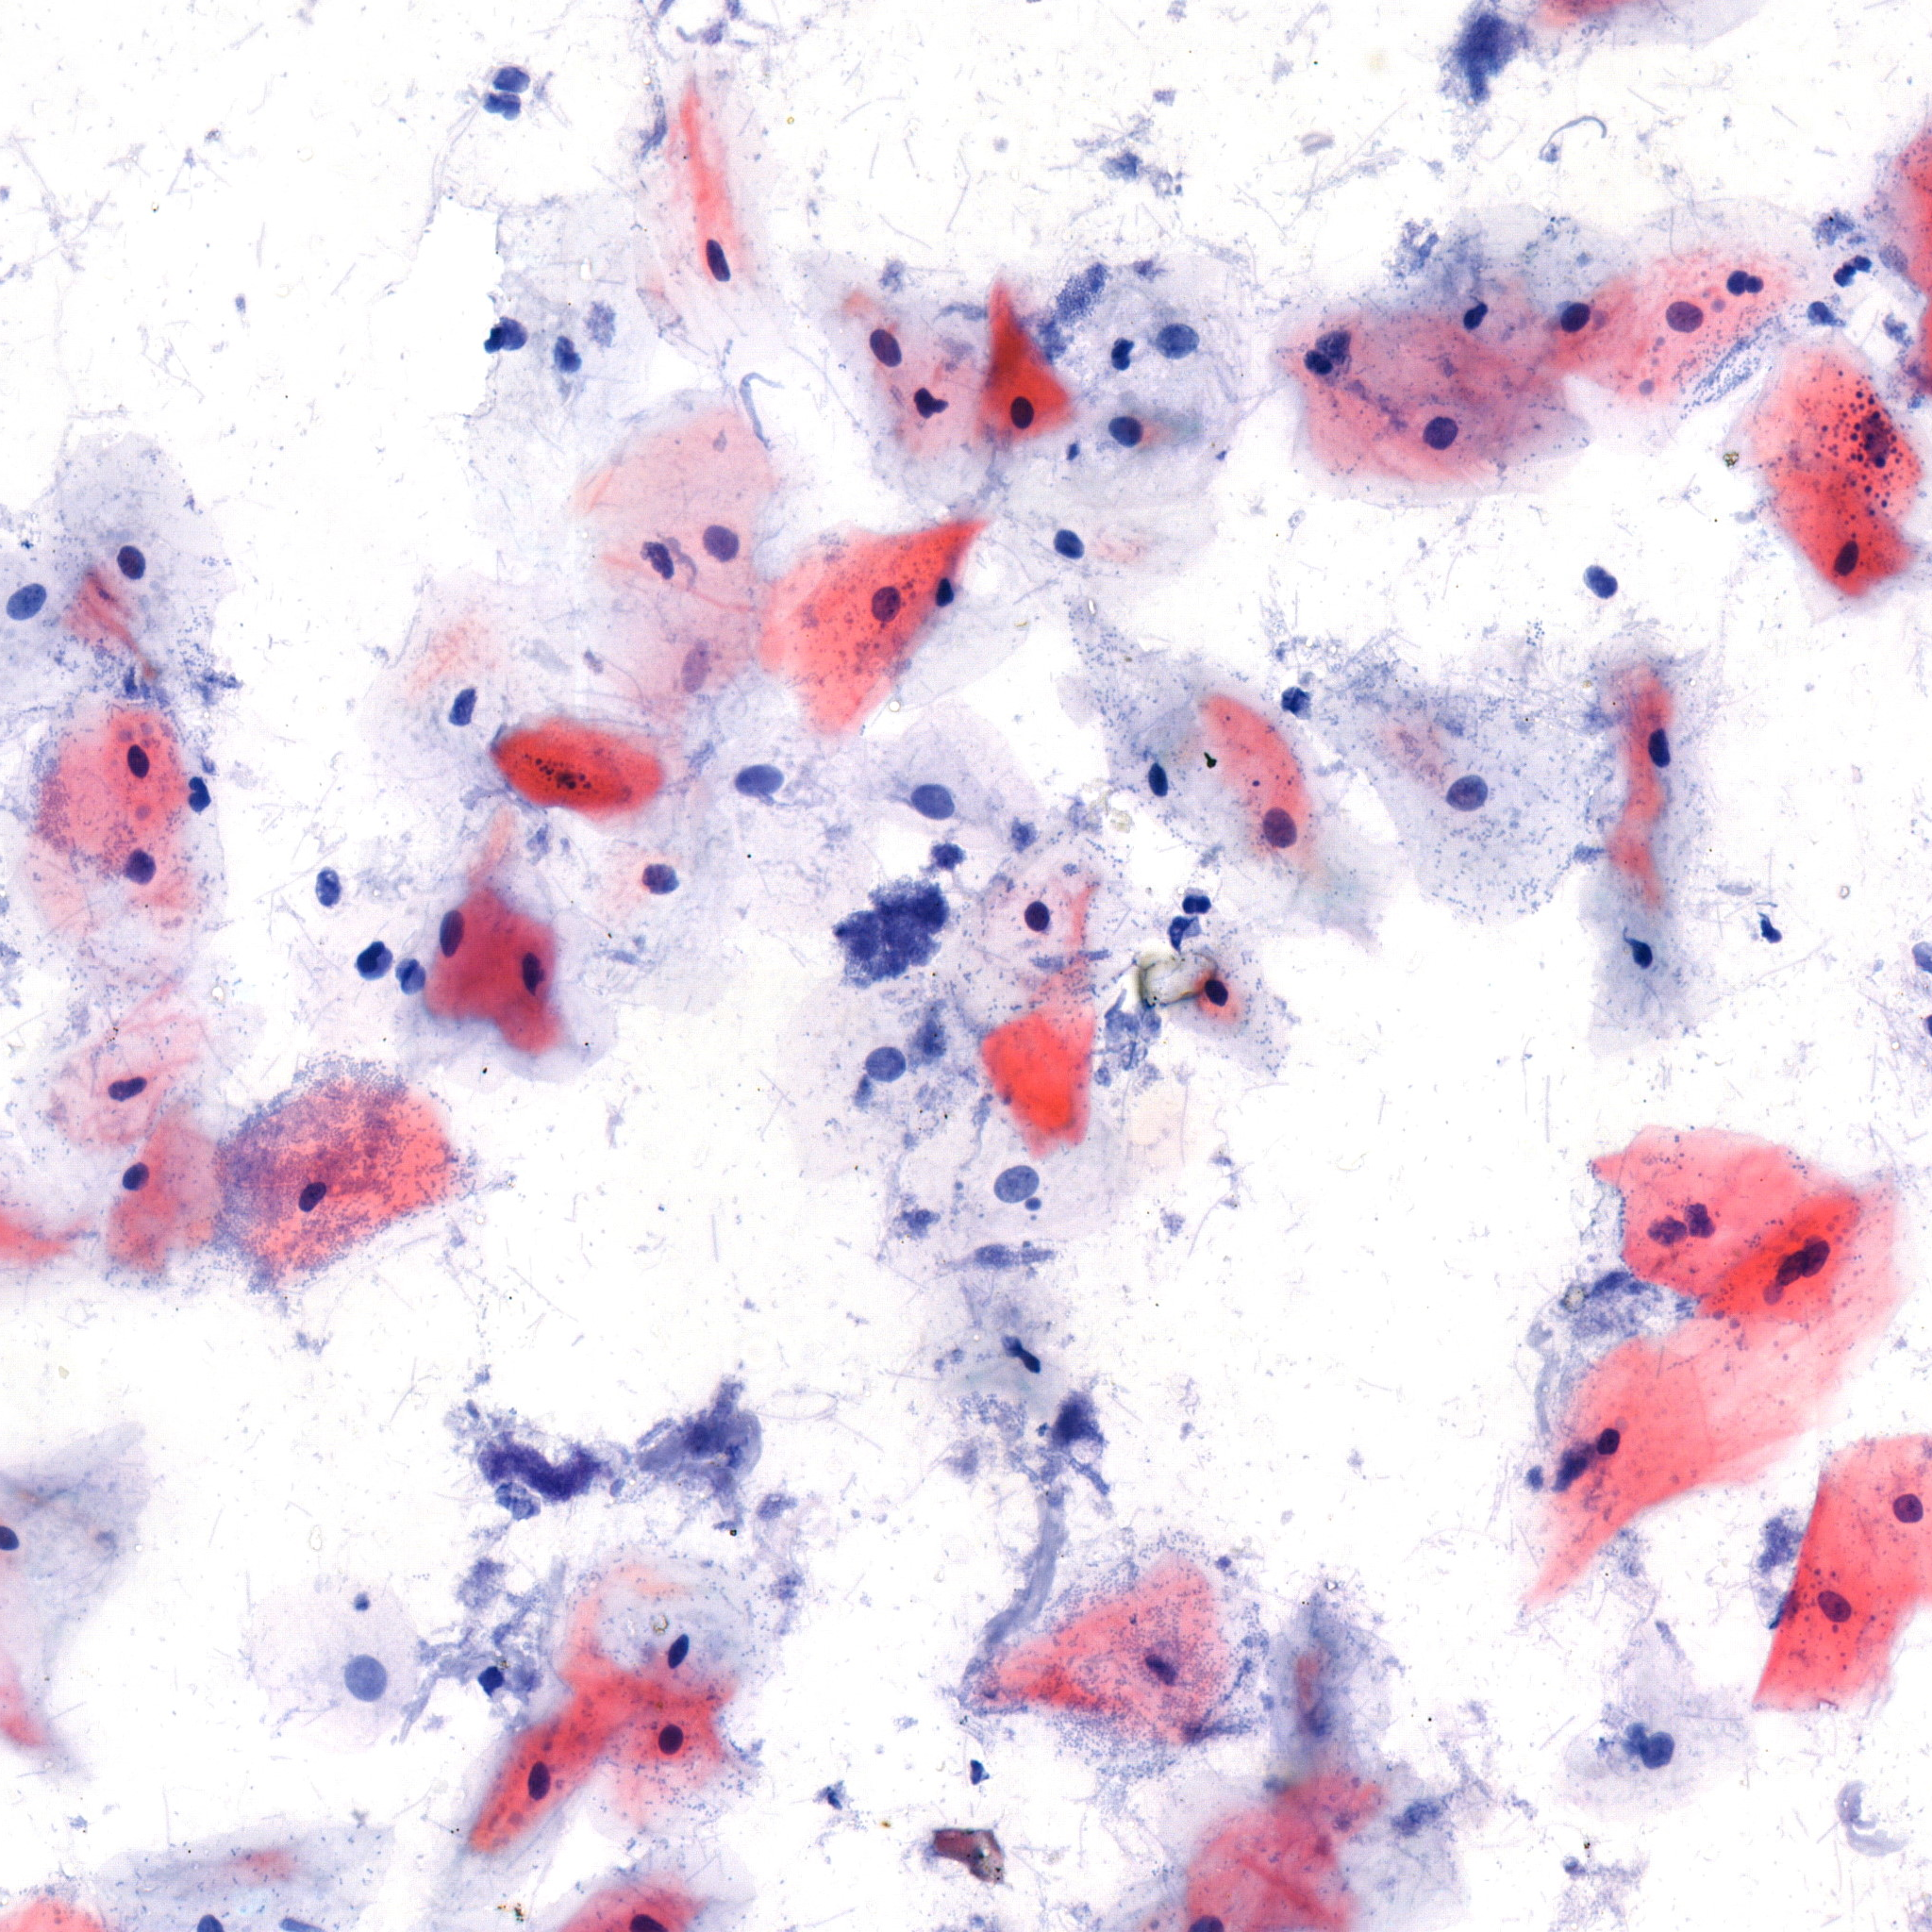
Oral exfoliative cytology (brush sample), Pap stain.
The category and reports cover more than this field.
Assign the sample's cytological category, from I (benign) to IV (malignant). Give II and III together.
Category I: benign squamous cells without atypia.
Original report on the patient: Normal.
Later read of this slide: NILM.
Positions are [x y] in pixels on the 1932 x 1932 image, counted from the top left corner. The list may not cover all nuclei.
Nuclei: [717 260]; [1684 316]; [885 347]; [1319 361]; [931 402]; [1022 413]; [1126 431]; [1440 433]; [721 543]; [1847 559]; [658 560]; [131 563]; [26 601]; [886 605]; [1658 748]; [138 761]; [1158 779]; [1466 793]; [932 801]; [1279 829]; [139 866]; [659 878]; [1037 916]; [451 933]; [533 973]; [1215 992]; [884 1064]; [127 1089]; [313 1197]; [1699 1220]; [1666 1232]; [1818 1258]; [1792 1267]; [1607 1441]; [1908 1508]; [1835 1607]; [678 1651]; [671 1740]; [539 1781]